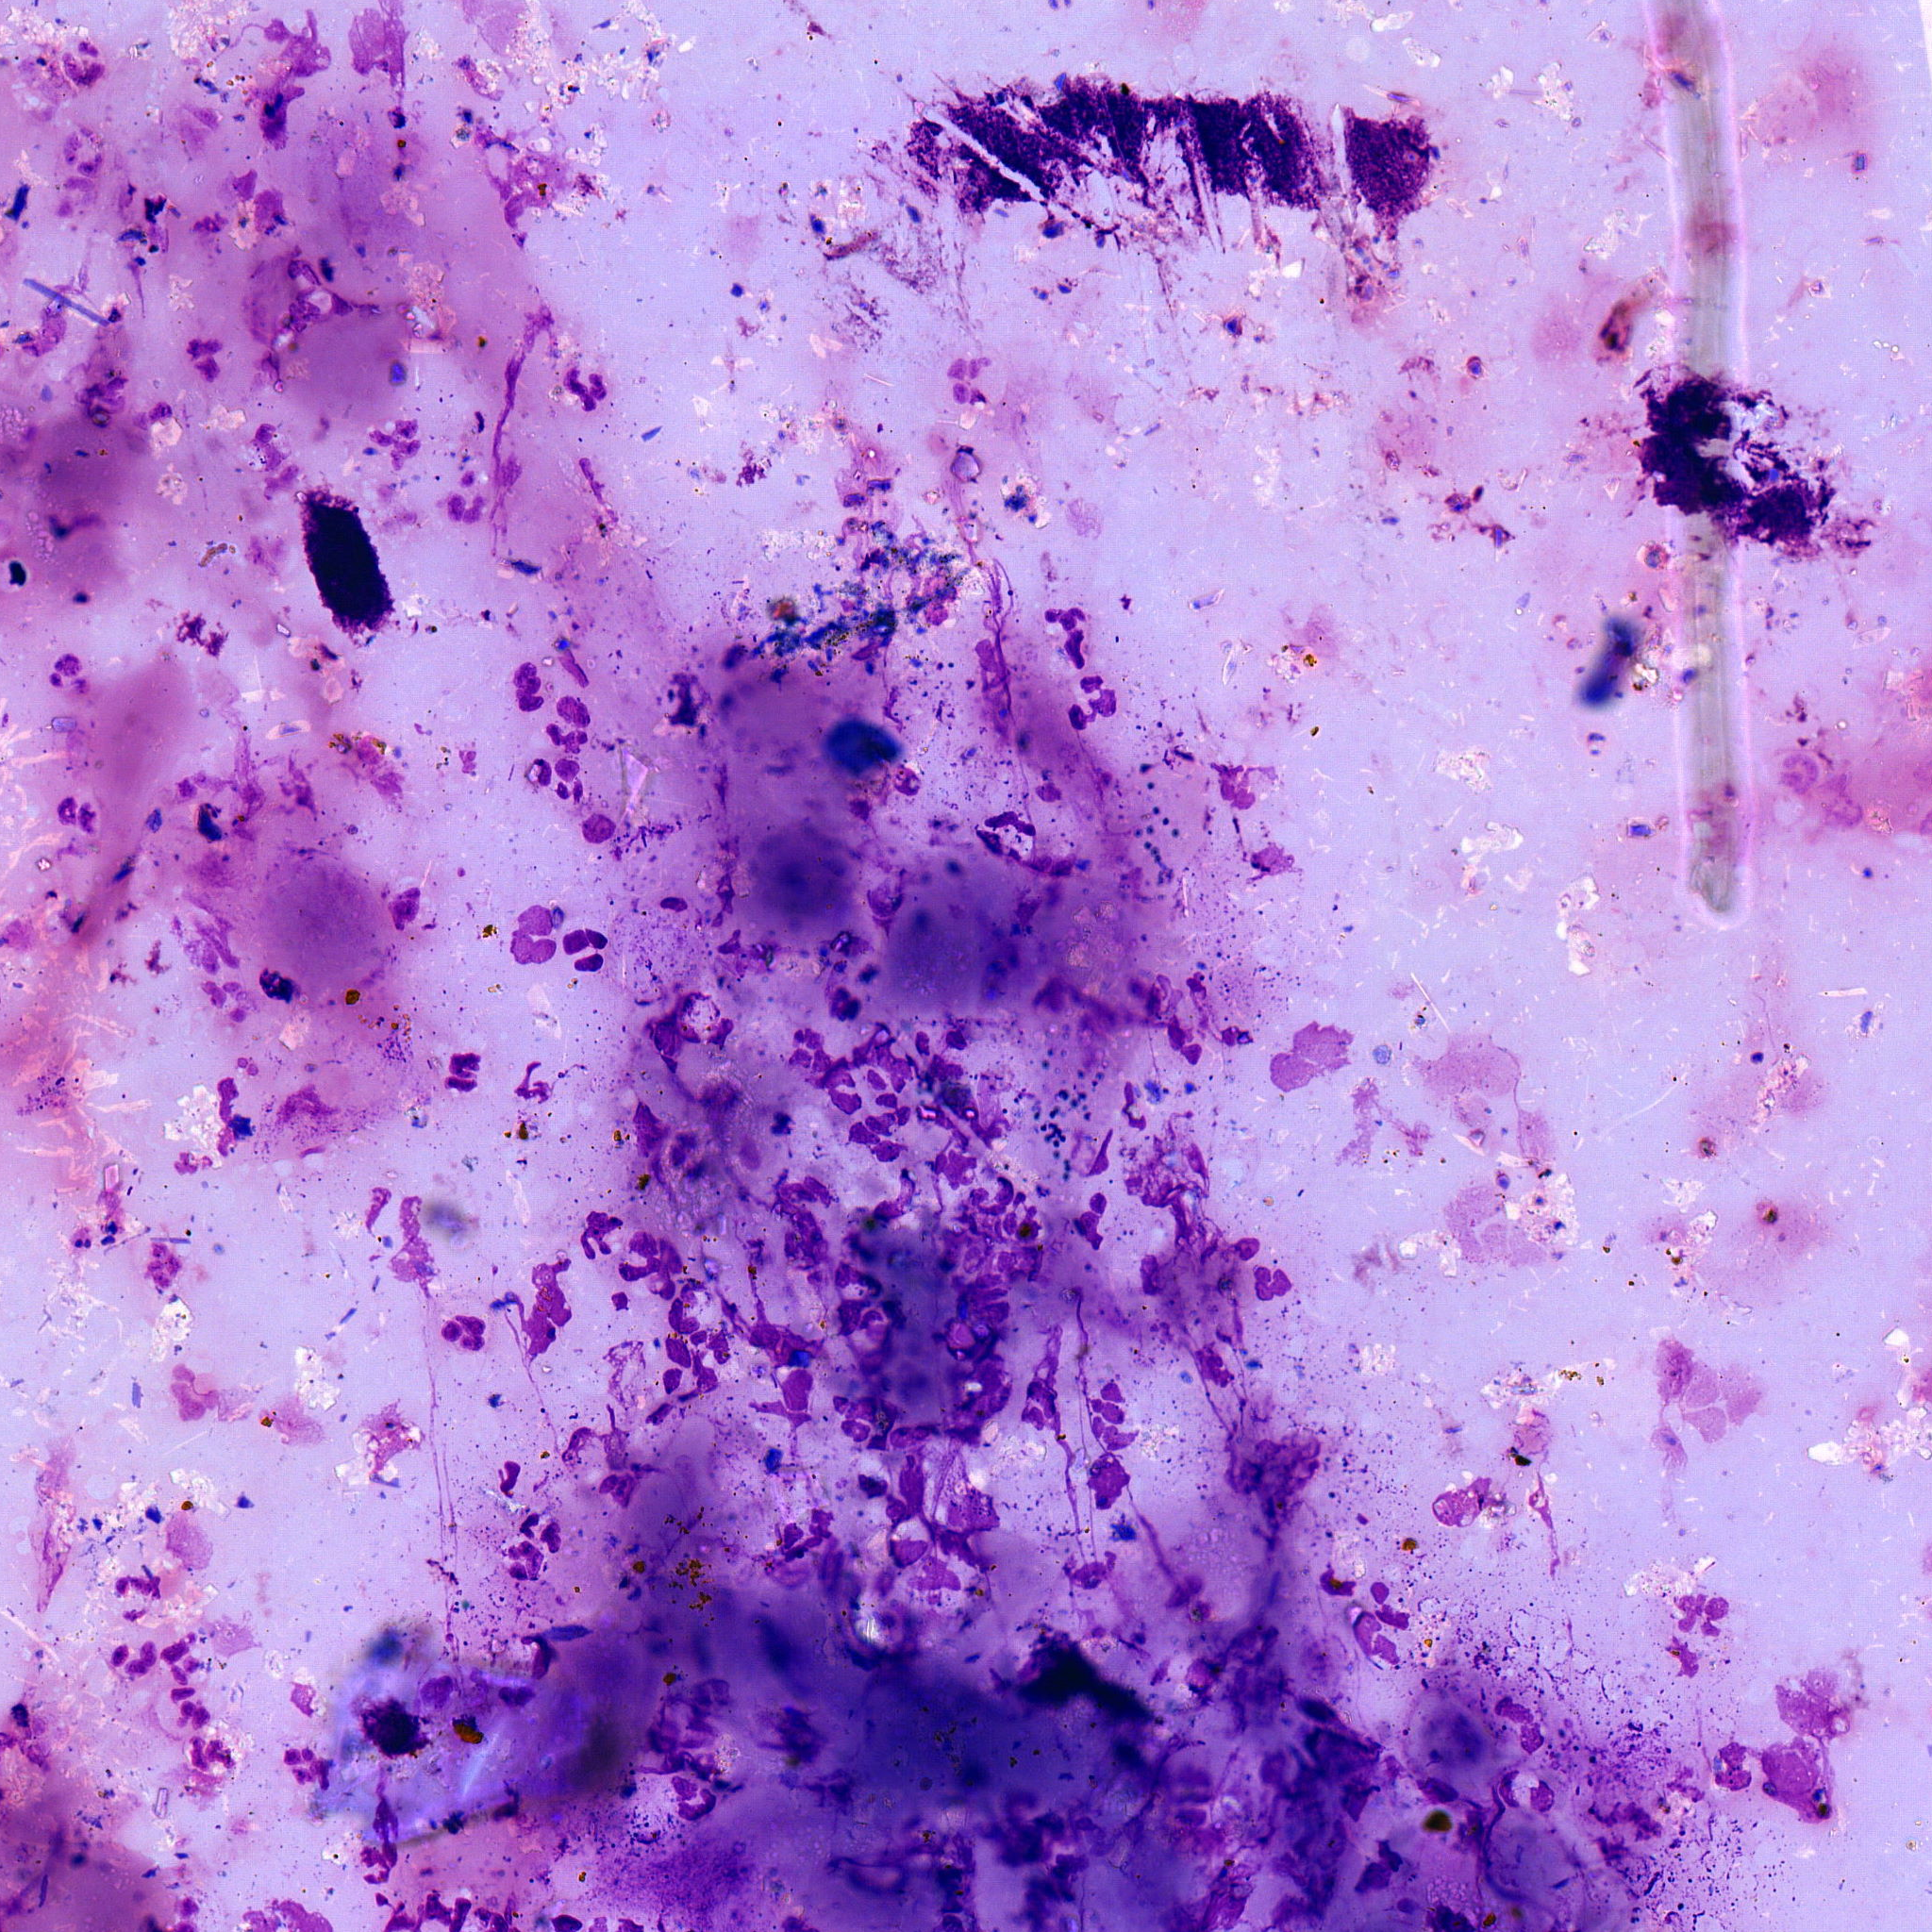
Brush smear from the mouth, May-Grünwald-Giemsa stain.
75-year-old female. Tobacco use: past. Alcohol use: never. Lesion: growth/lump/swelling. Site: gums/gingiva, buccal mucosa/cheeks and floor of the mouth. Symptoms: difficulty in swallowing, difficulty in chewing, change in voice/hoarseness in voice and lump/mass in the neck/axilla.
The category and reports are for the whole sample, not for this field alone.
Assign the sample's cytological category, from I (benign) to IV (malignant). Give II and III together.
Category IV: malignant cells with marked atypia.
Patient's initial cytology report: Squamous cell carcinoma.
Review of this slide: SCC (overlapped with inflammation, fibrin material).
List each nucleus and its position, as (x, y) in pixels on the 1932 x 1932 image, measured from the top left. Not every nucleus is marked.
1. Nucleus: (864, 745)